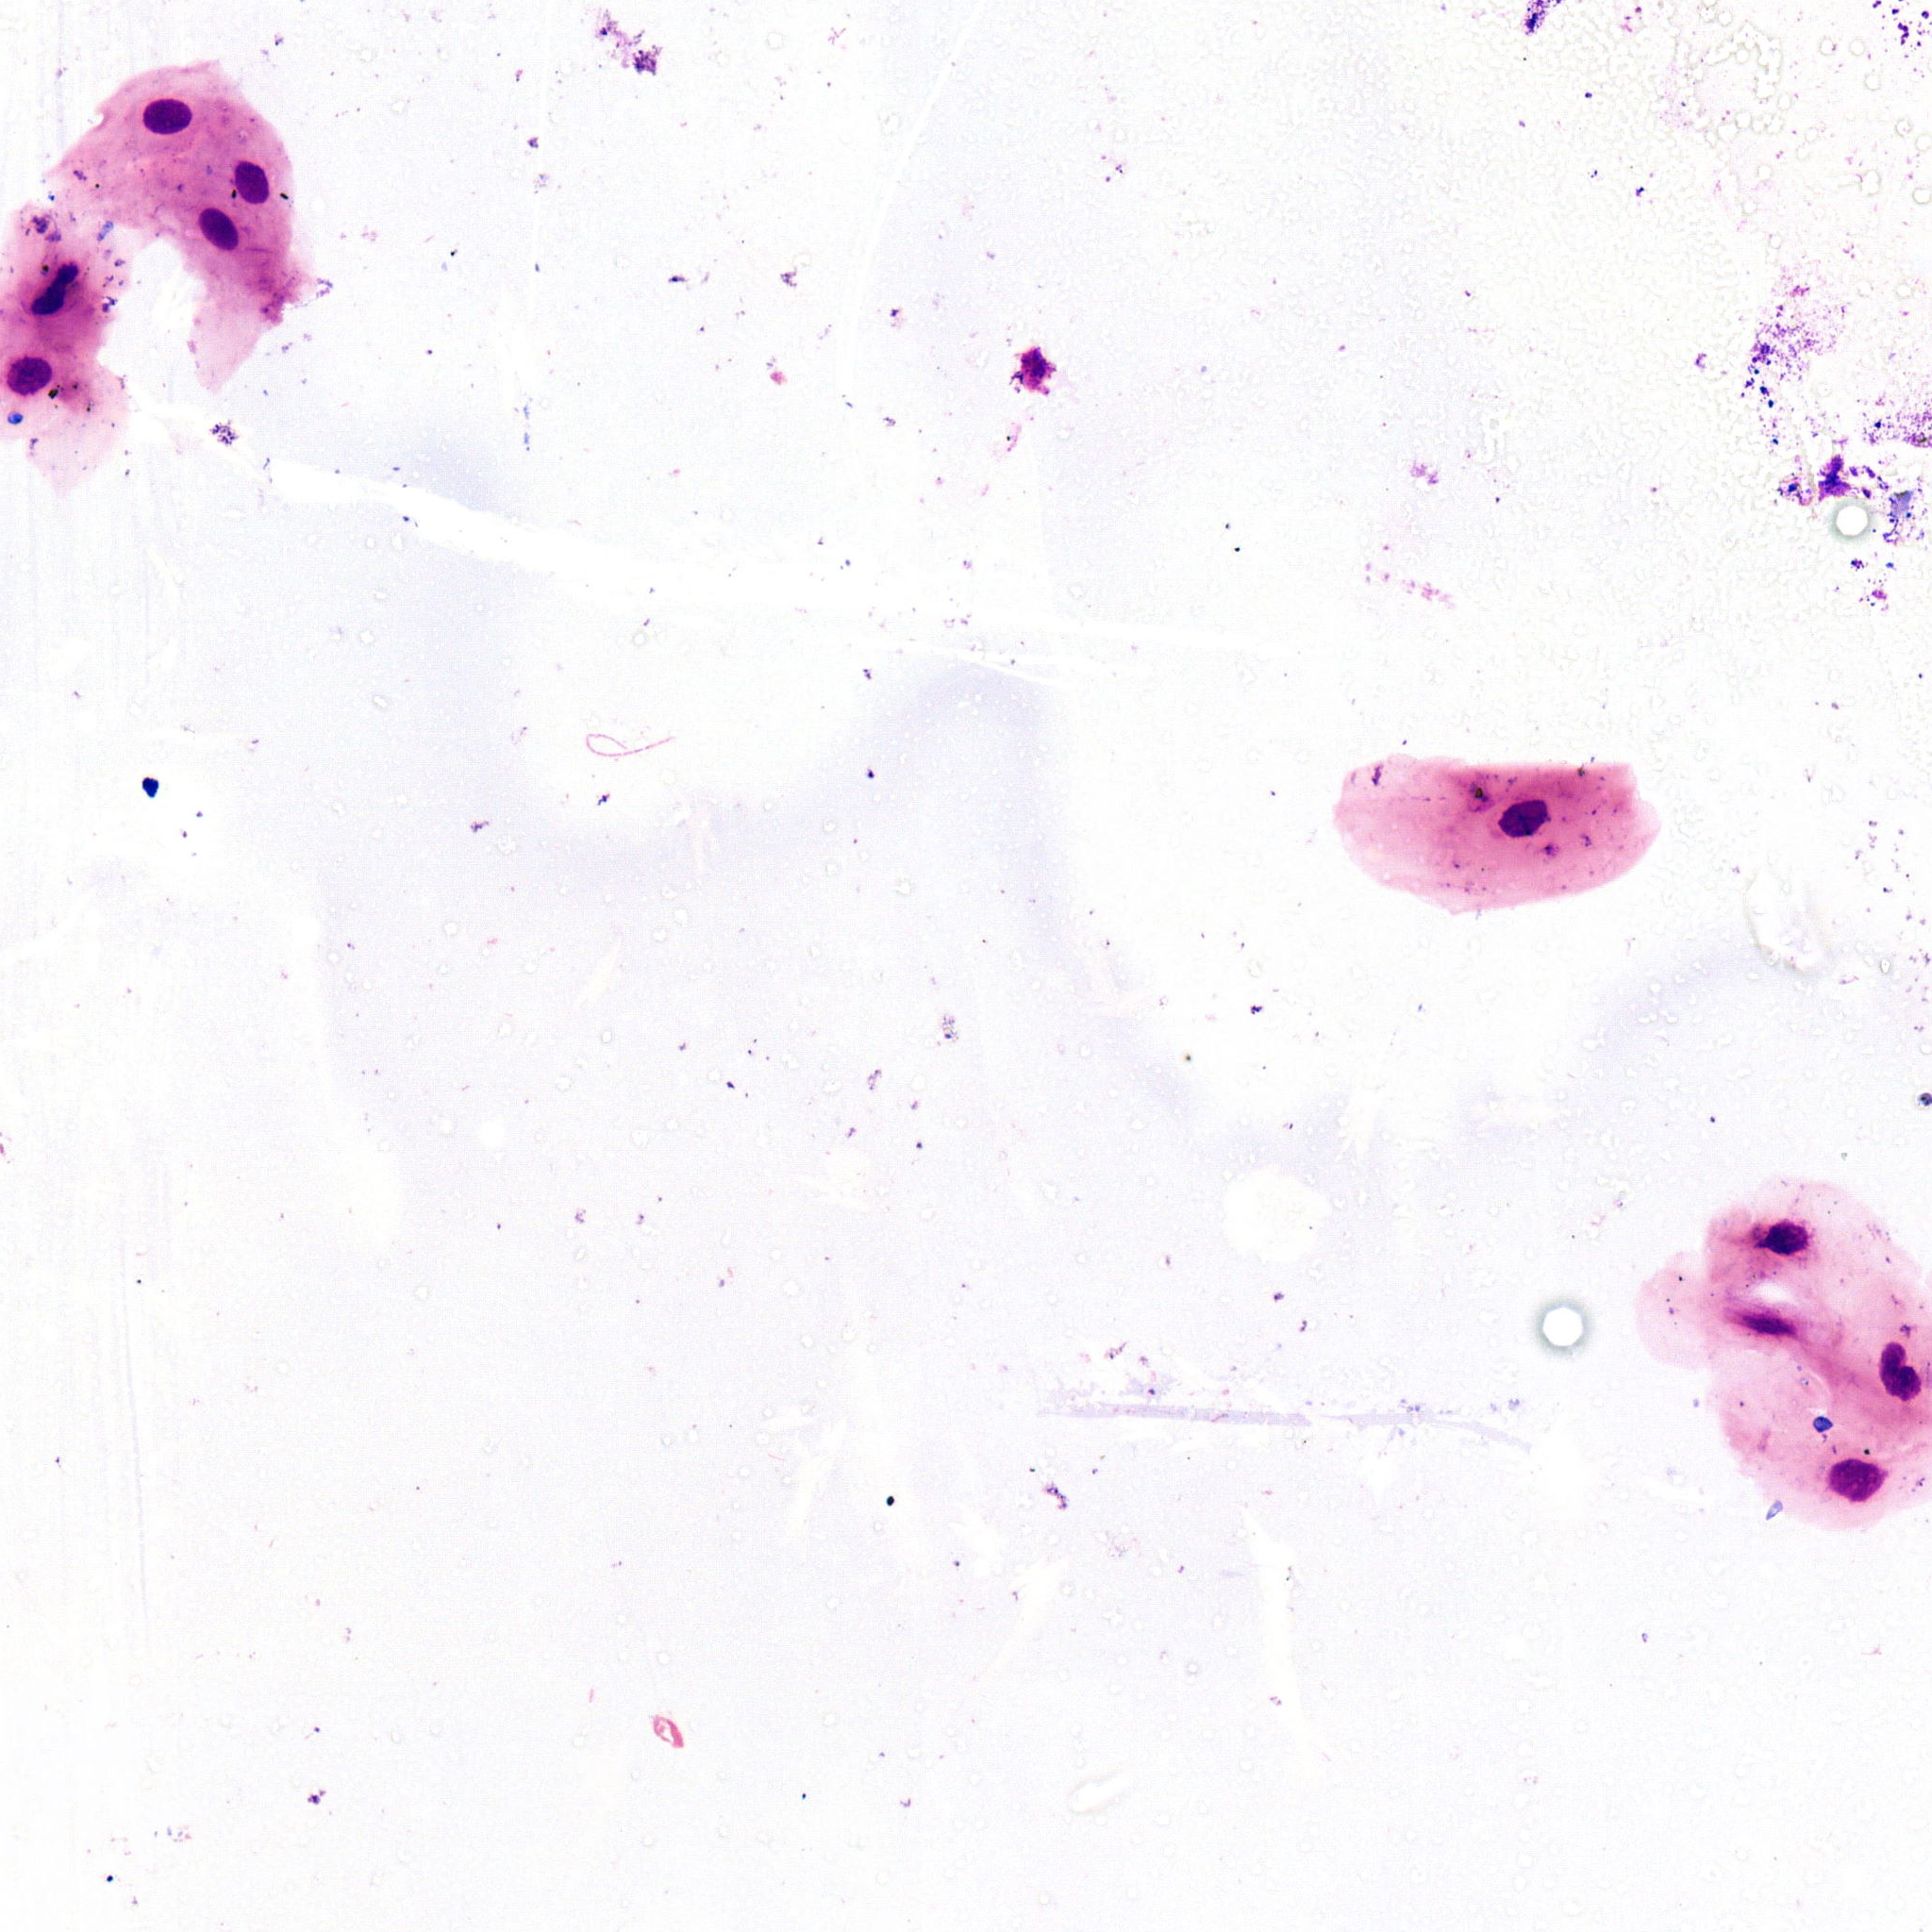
Oral brush cytology, MGG stain.
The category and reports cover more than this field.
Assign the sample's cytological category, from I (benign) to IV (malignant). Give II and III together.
Category I: benign squamous cells without atypia.
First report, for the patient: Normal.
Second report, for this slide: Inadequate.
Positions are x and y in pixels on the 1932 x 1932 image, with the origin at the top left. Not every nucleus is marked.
Nuclei: x=167, y=116; x=252, y=183; x=218, y=229; x=48, y=300; x=29, y=375; x=1524, y=818; x=1787, y=1237; x=1901, y=1371; x=1857, y=1480